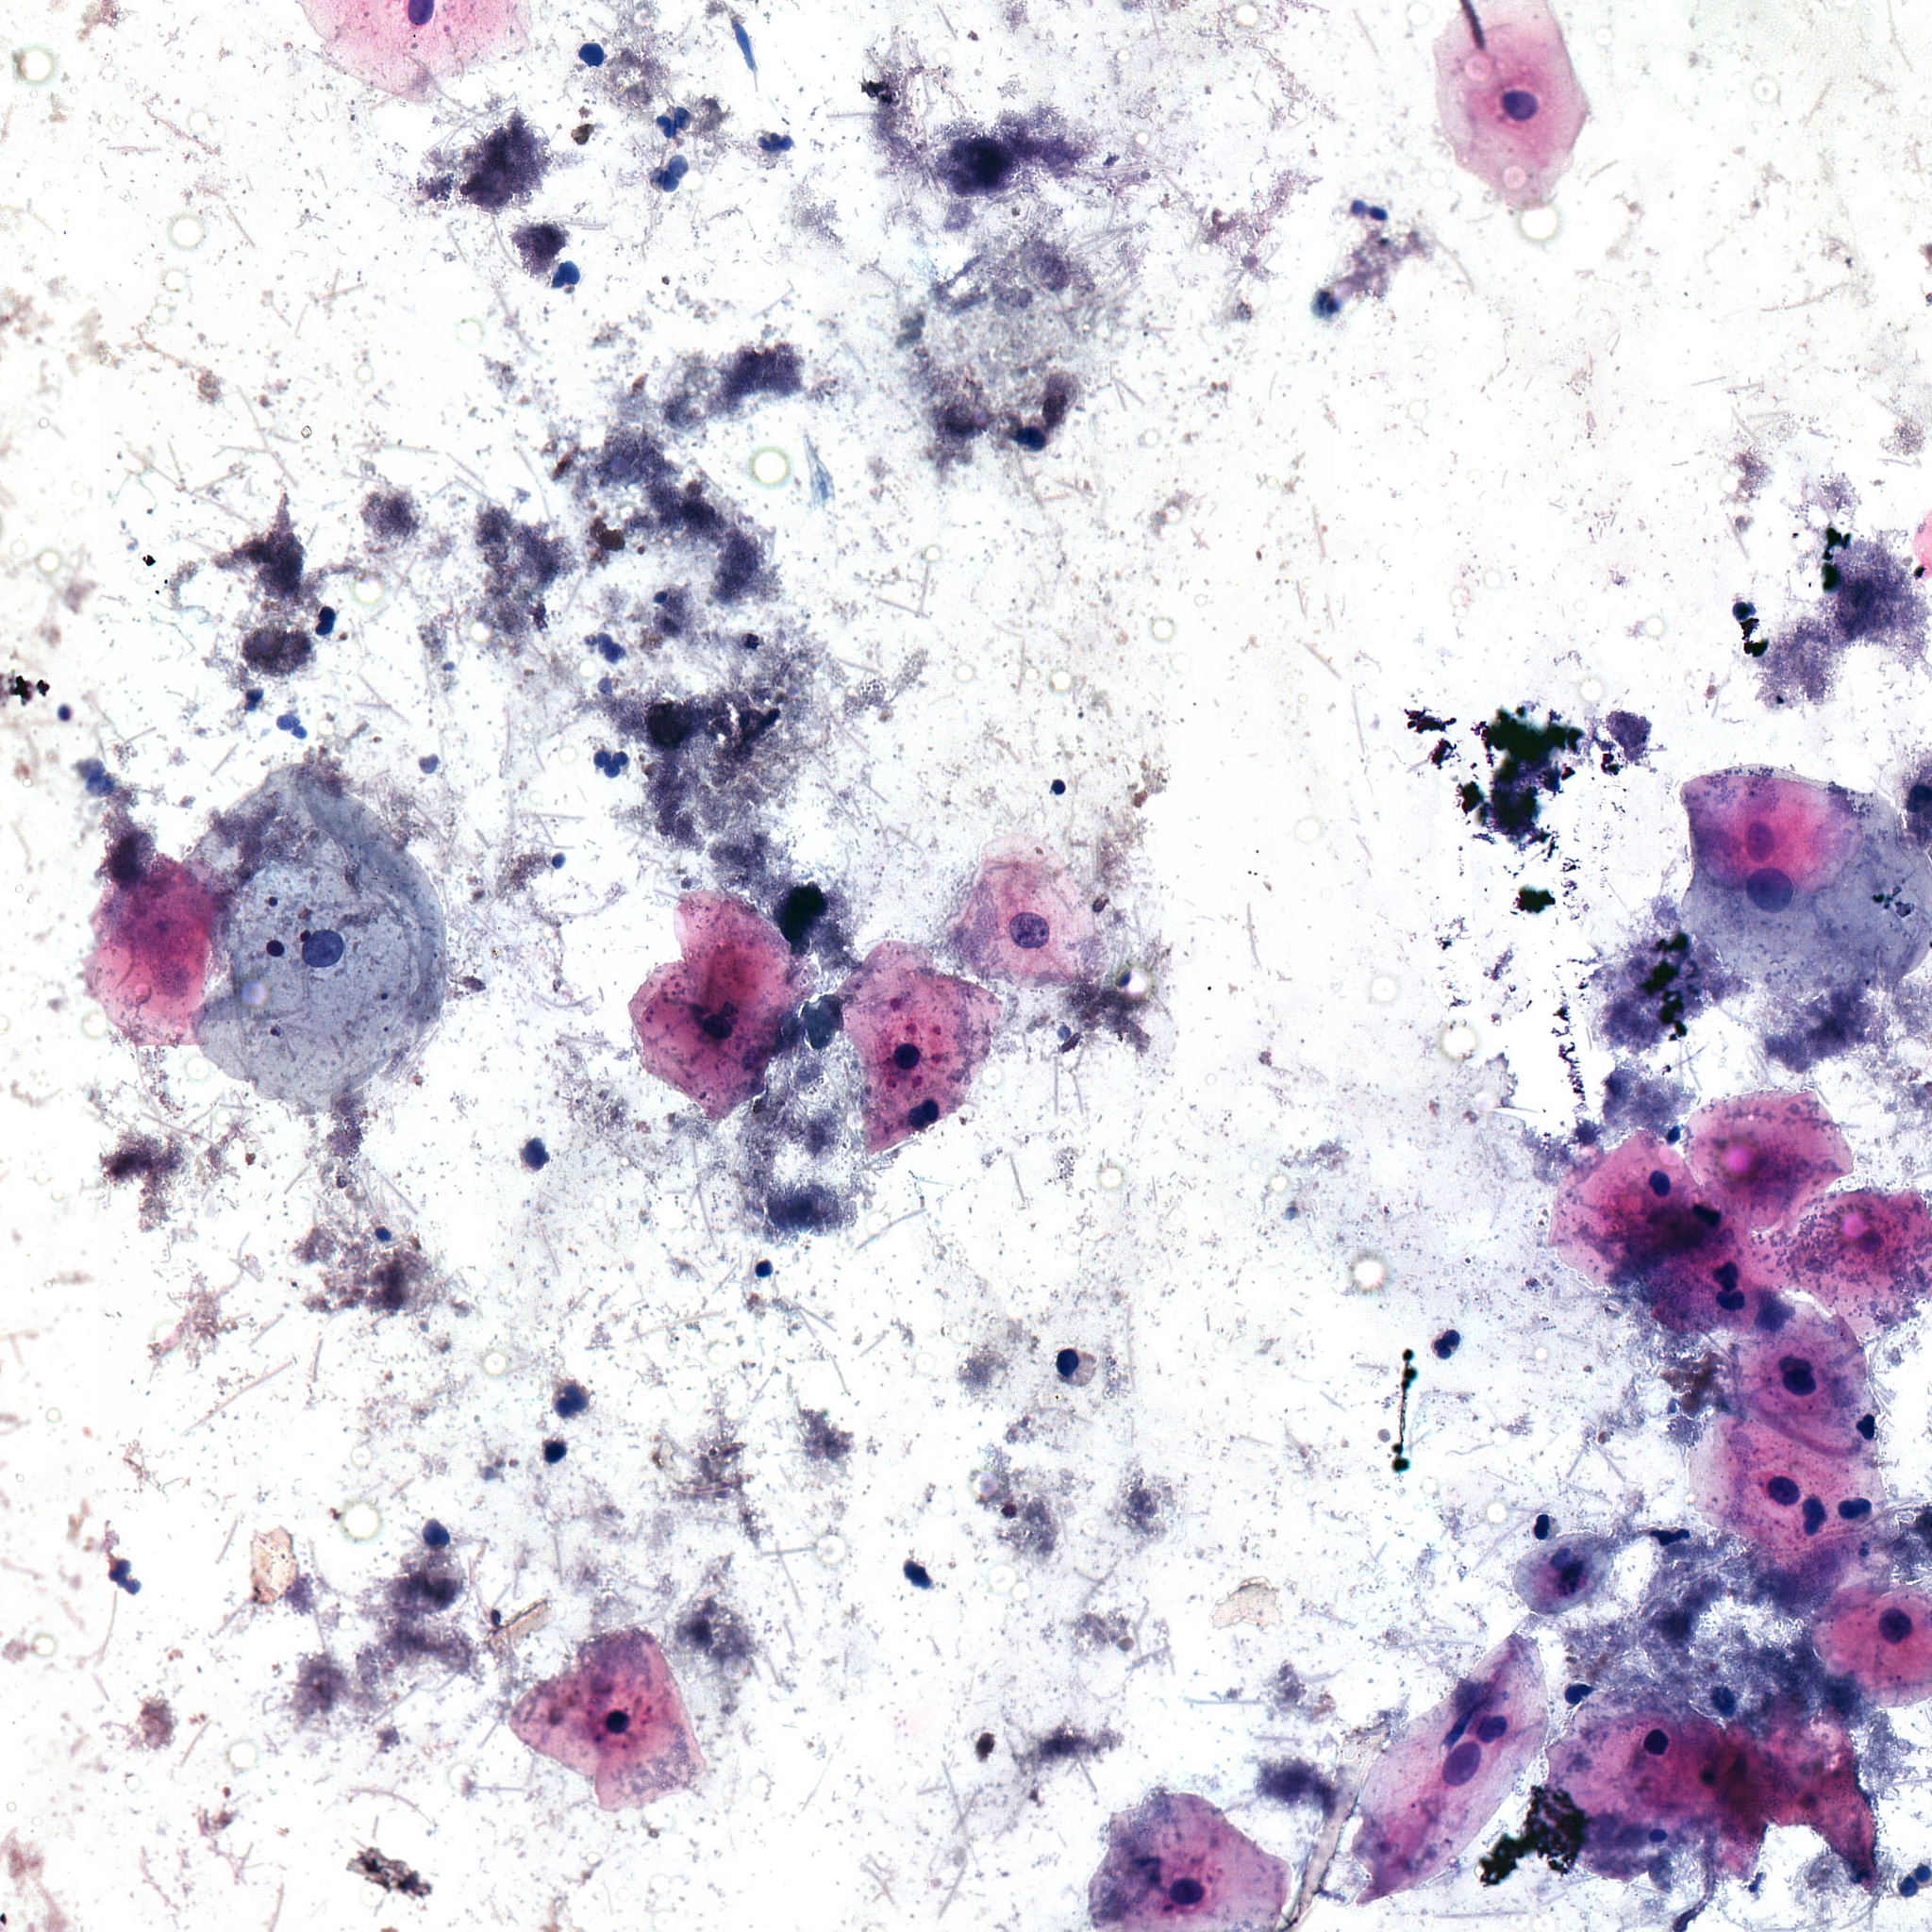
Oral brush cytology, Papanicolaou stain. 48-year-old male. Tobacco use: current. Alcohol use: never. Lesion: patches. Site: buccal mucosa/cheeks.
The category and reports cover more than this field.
Sample category I (scale I to IV): benign squamous cells without atypia.
Original report on the patient: Normal.
Later read of this slide: NILM.
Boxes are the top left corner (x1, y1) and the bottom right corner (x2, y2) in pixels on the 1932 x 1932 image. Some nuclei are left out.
Nuclei: x1=408, y1=0, x2=435, y2=26; x1=1503, y1=91, x2=1539, y2=119; x1=1747, y1=823, x2=1773, y2=860; x1=1749, y1=869, x2=1790, y2=911; x1=1009, y1=912, x2=1051, y2=947; x1=303, y1=929, x2=343, y2=967; x1=704, y1=1016, x2=731, y2=1038; x1=895, y1=1042, x2=920, y2=1070; x1=1651, y1=1171, x2=1670, y2=1196; x1=1859, y1=1231, x2=1881, y2=1253; x1=1784, y1=1372, x2=1815, y2=1396; x1=1766, y1=1476, x2=1802, y2=1506; x1=1879, y1=1607, x2=1913, y2=1646; x1=607, y1=1711, x2=628, y2=1733; x1=1641, y1=1728, x2=1670, y2=1757; x1=1442, y1=1742, x2=1482, y2=1789; x1=1171, y1=1878, x2=1203, y2=1905